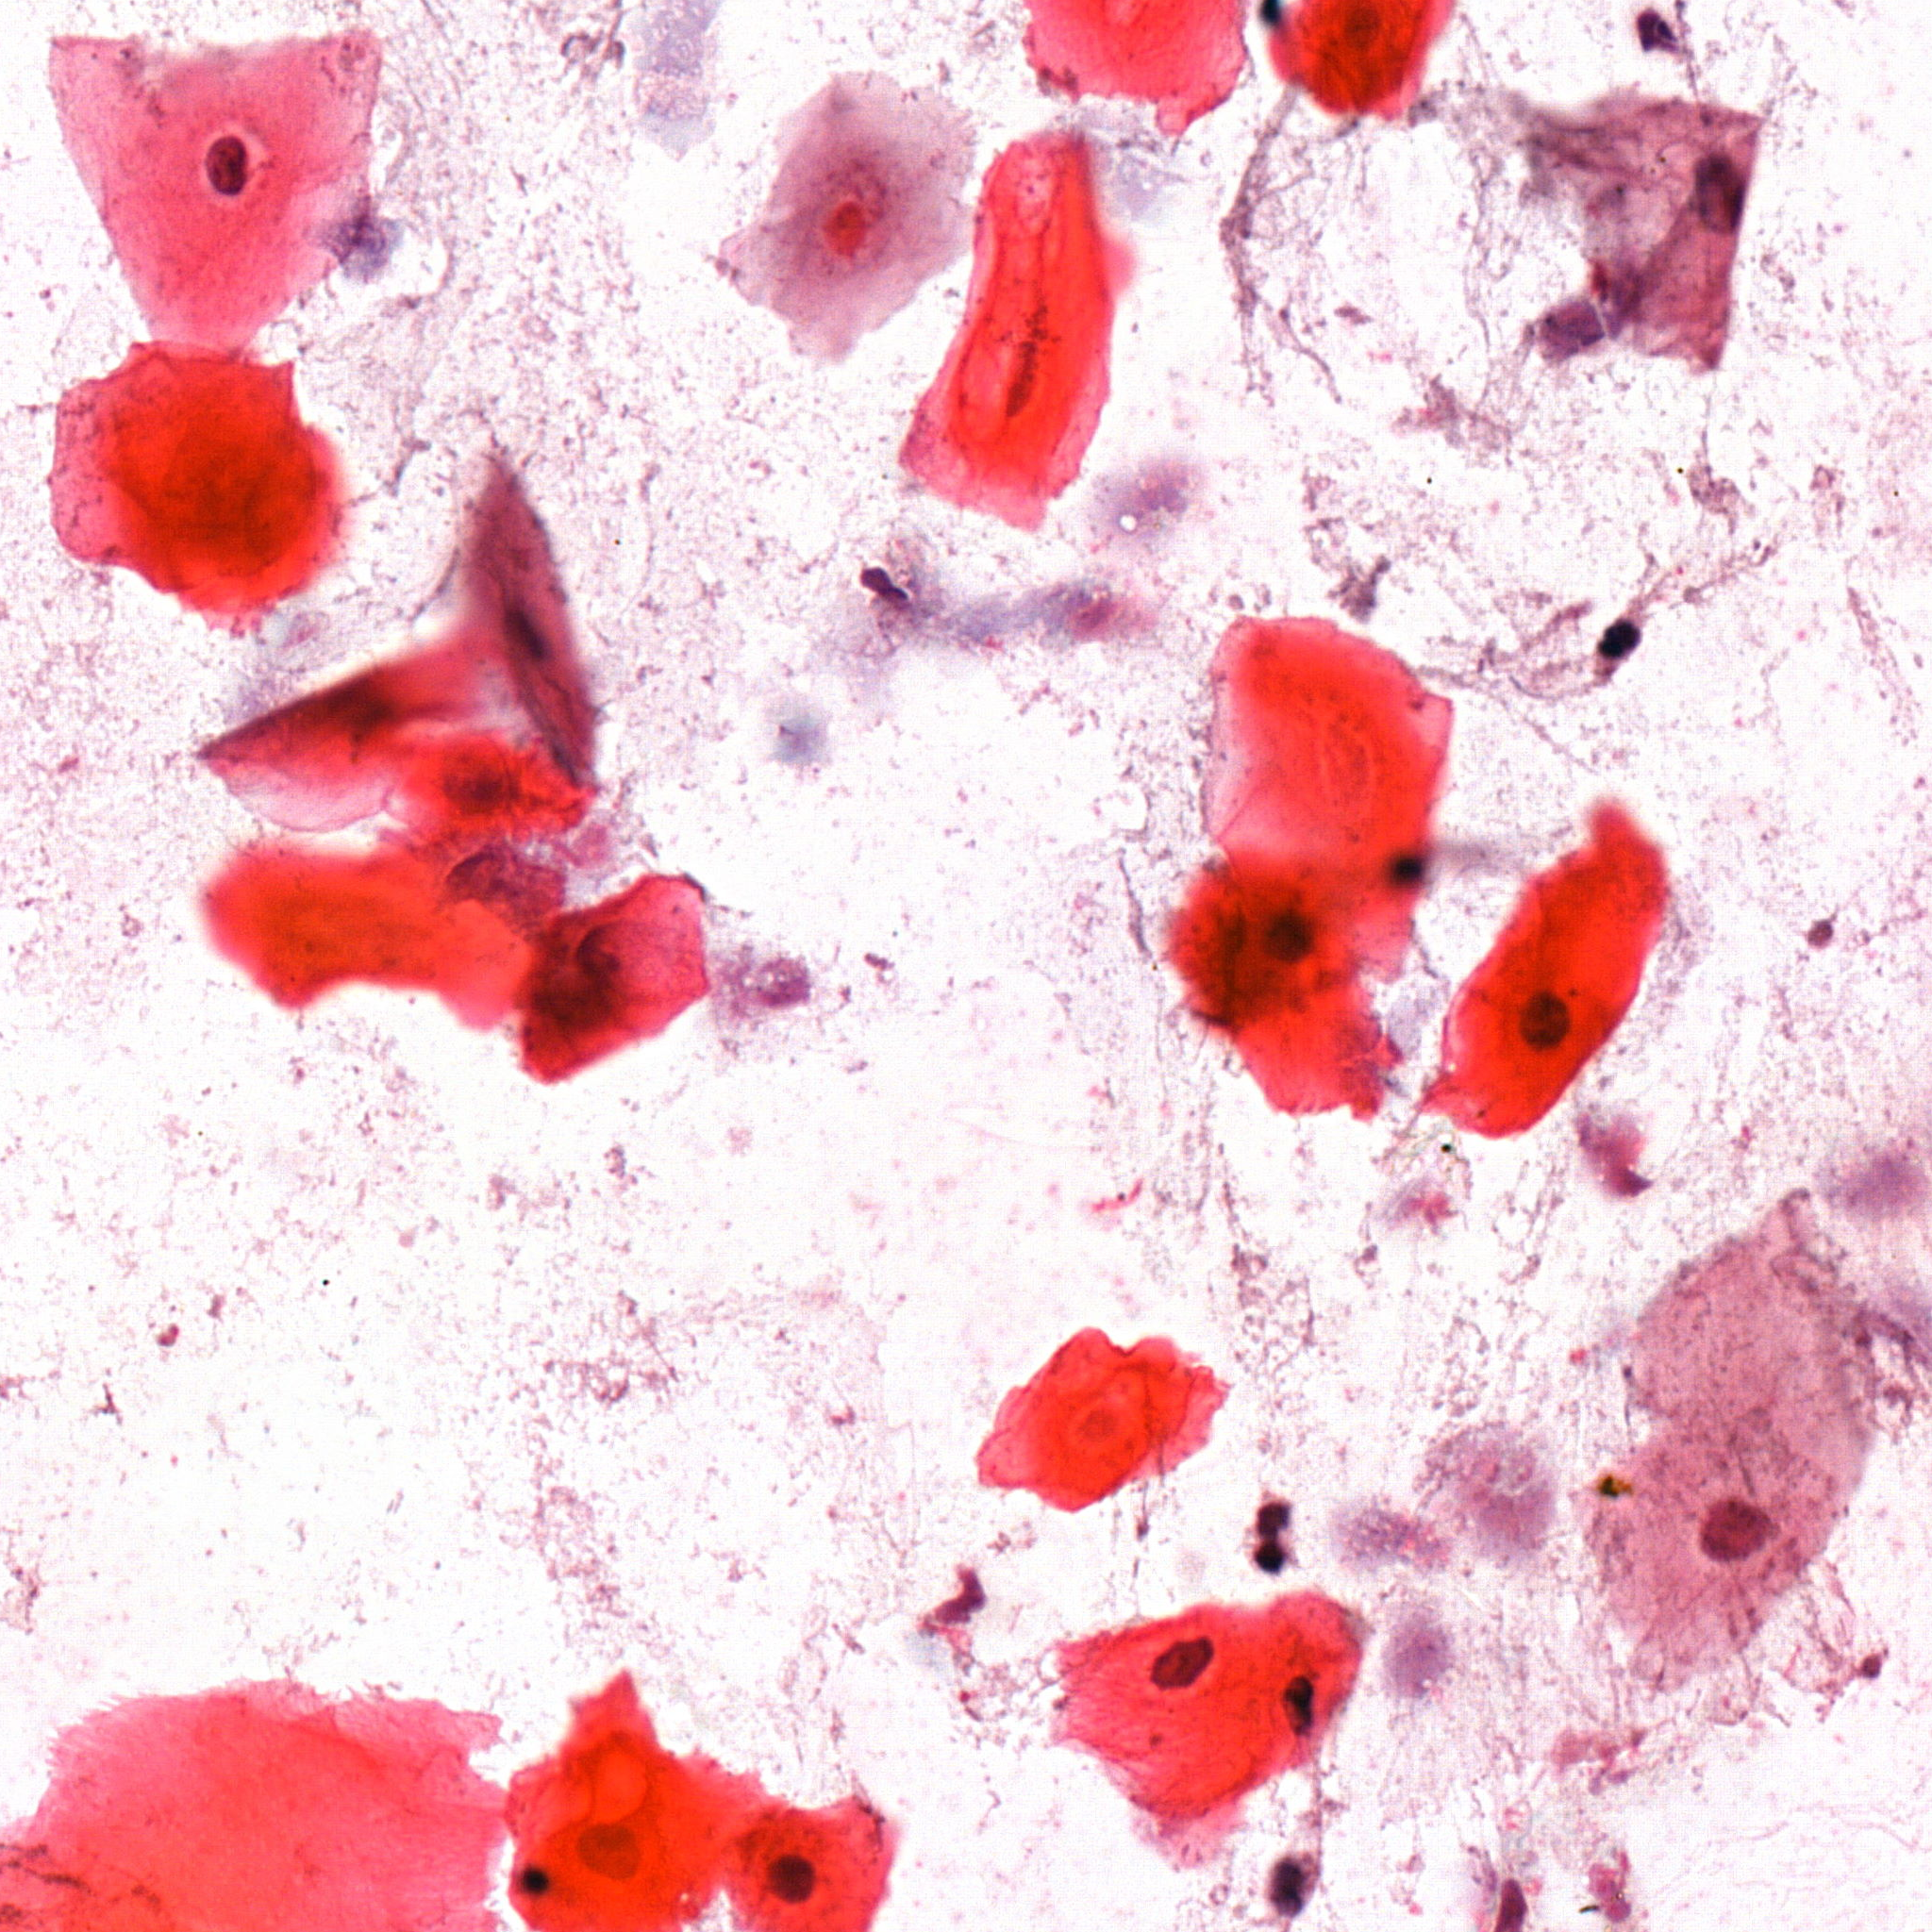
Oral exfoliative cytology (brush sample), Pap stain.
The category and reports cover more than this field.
Cytological category of the sample: II or III of IV, mild changes up to atypical or suspicious cells, not definitely malignant.
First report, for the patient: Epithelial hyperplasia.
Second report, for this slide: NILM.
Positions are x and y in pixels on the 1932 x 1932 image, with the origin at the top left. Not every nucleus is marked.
Nuclei: x=1363, y=32; x=226, y=165; x=1720, y=196; x=1411, y=872; x=1289, y=938; x=1544, y=1021; x=1097, y=1425; x=1733, y=1530; x=1182, y=1664; x=1299, y=1706; x=608, y=1851; x=792, y=1879